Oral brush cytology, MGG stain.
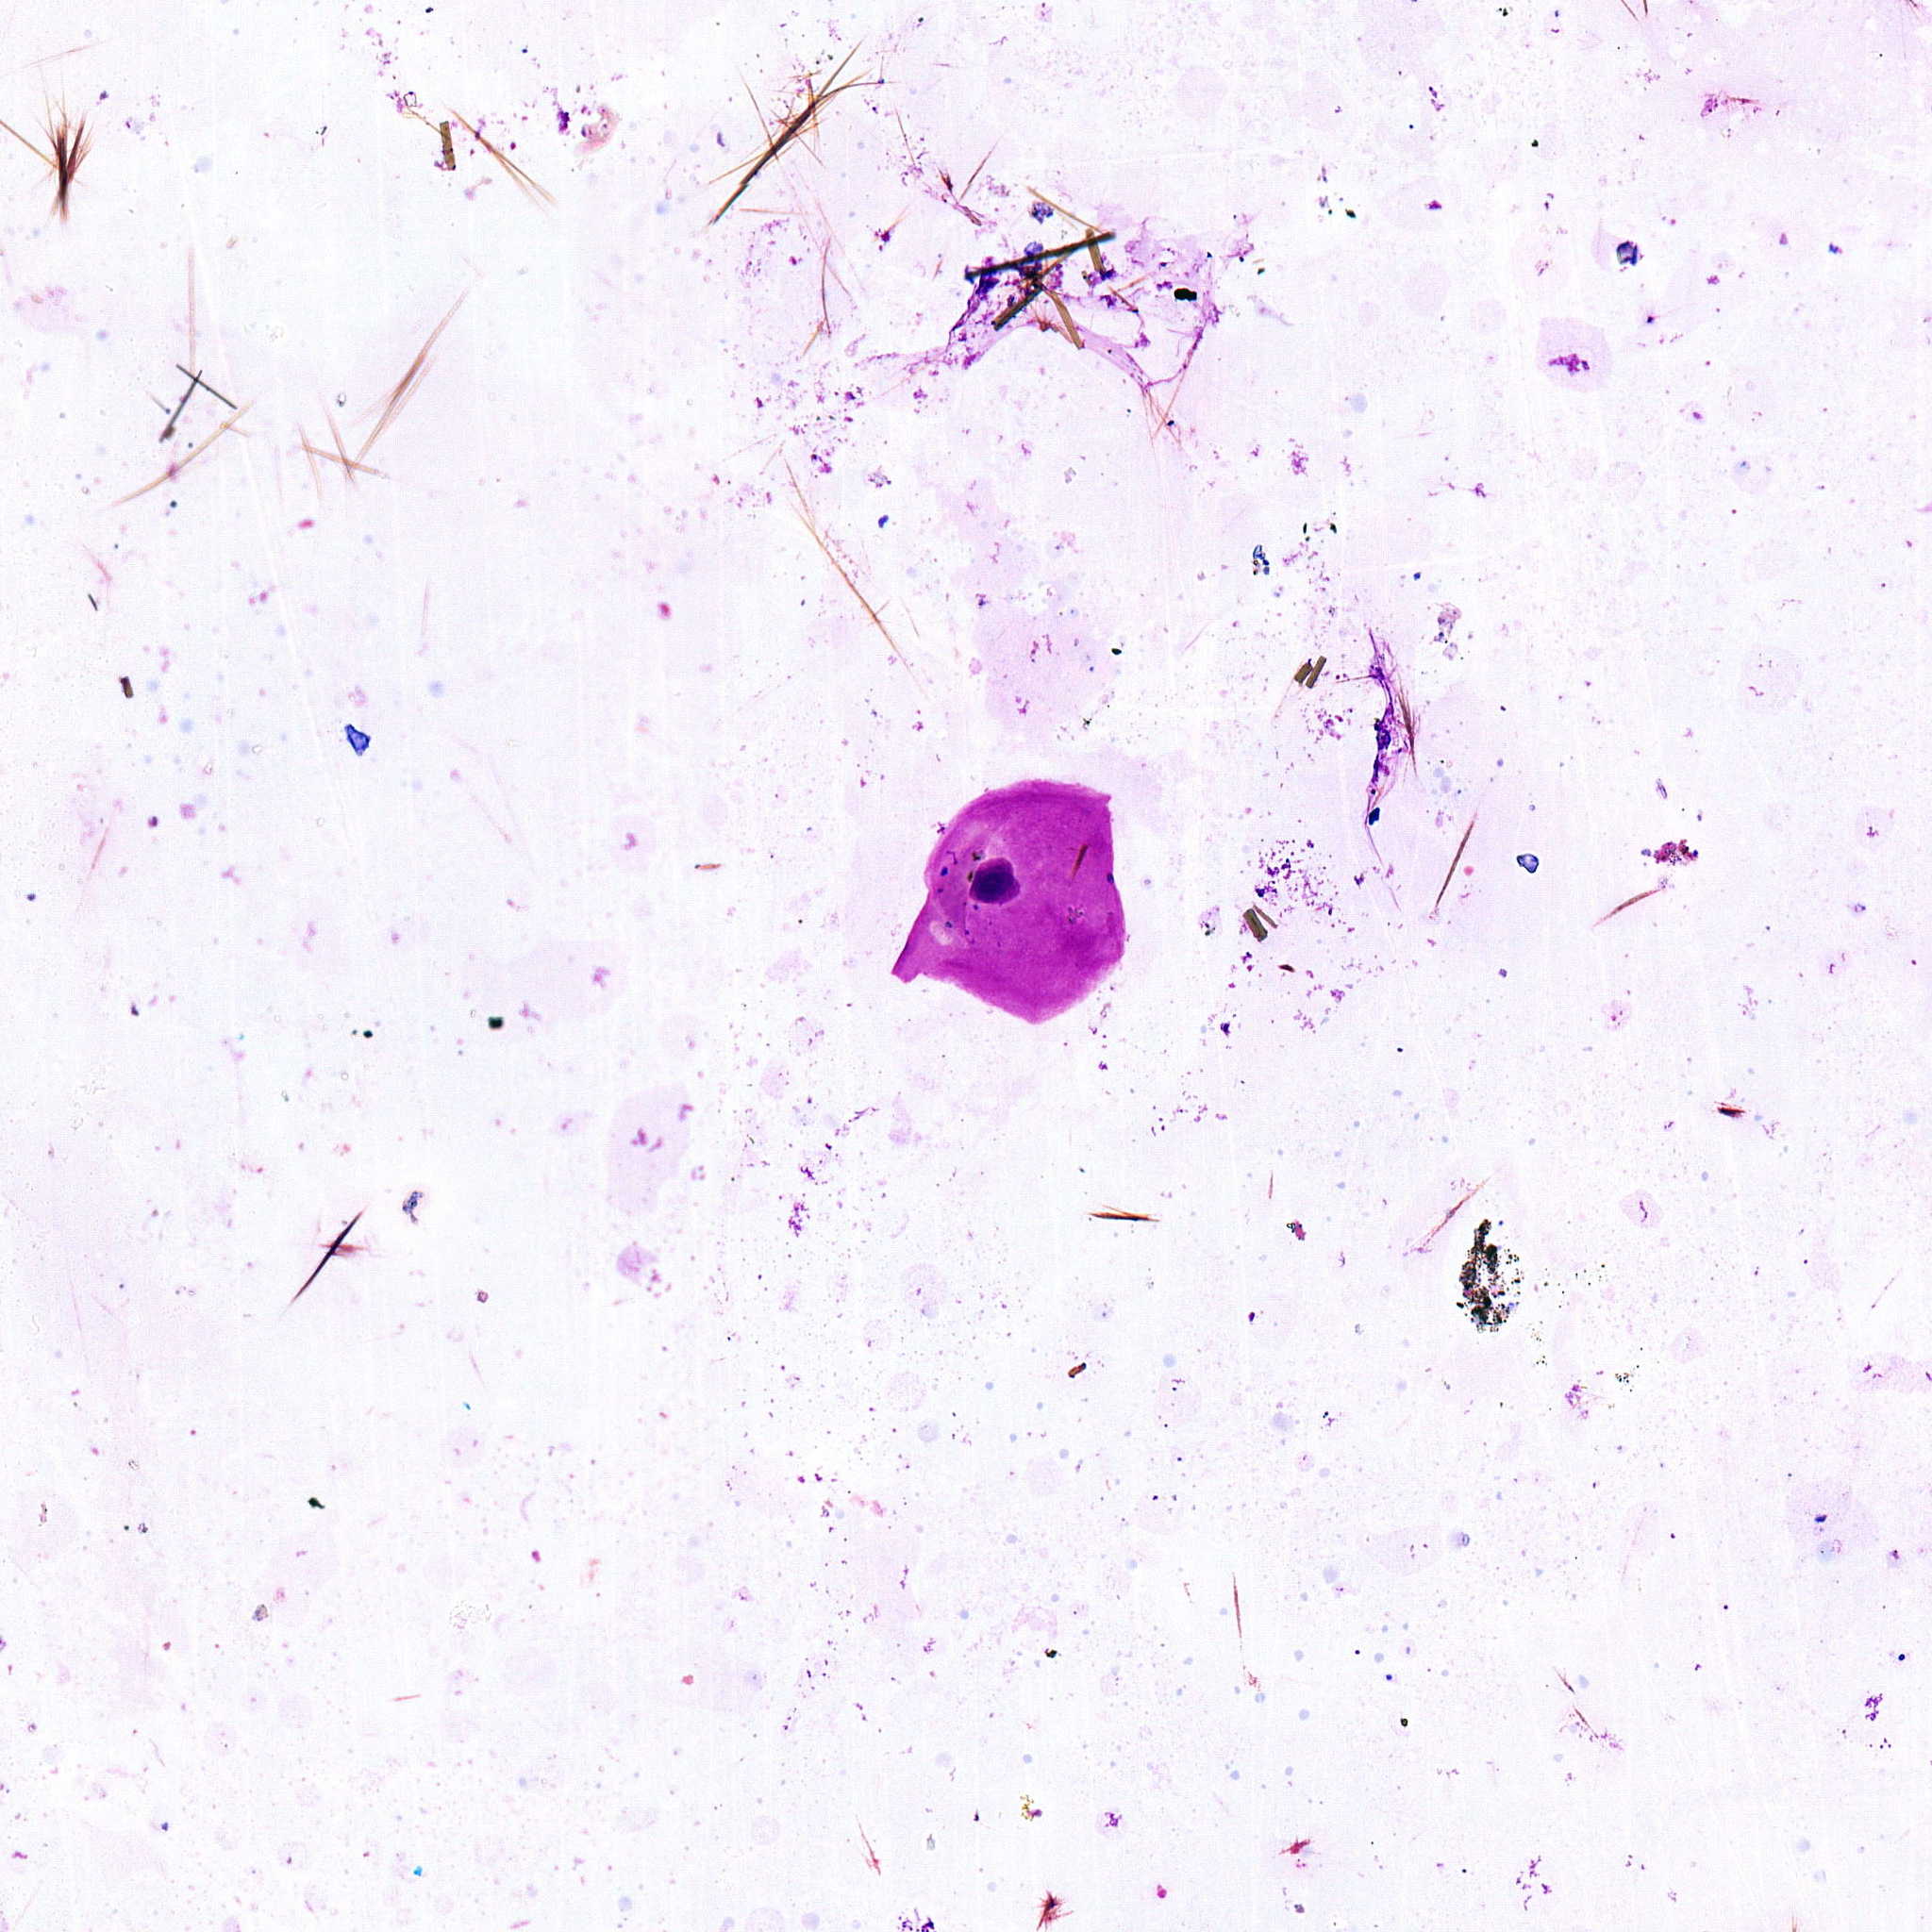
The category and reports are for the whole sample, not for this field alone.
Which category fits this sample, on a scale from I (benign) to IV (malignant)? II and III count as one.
Category I: benign squamous cells without atypia.
Original report on the patient: Normal.
Later read of this slide: NILM.
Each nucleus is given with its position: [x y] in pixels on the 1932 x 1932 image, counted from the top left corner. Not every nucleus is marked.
1. Nucleus: [994 882]